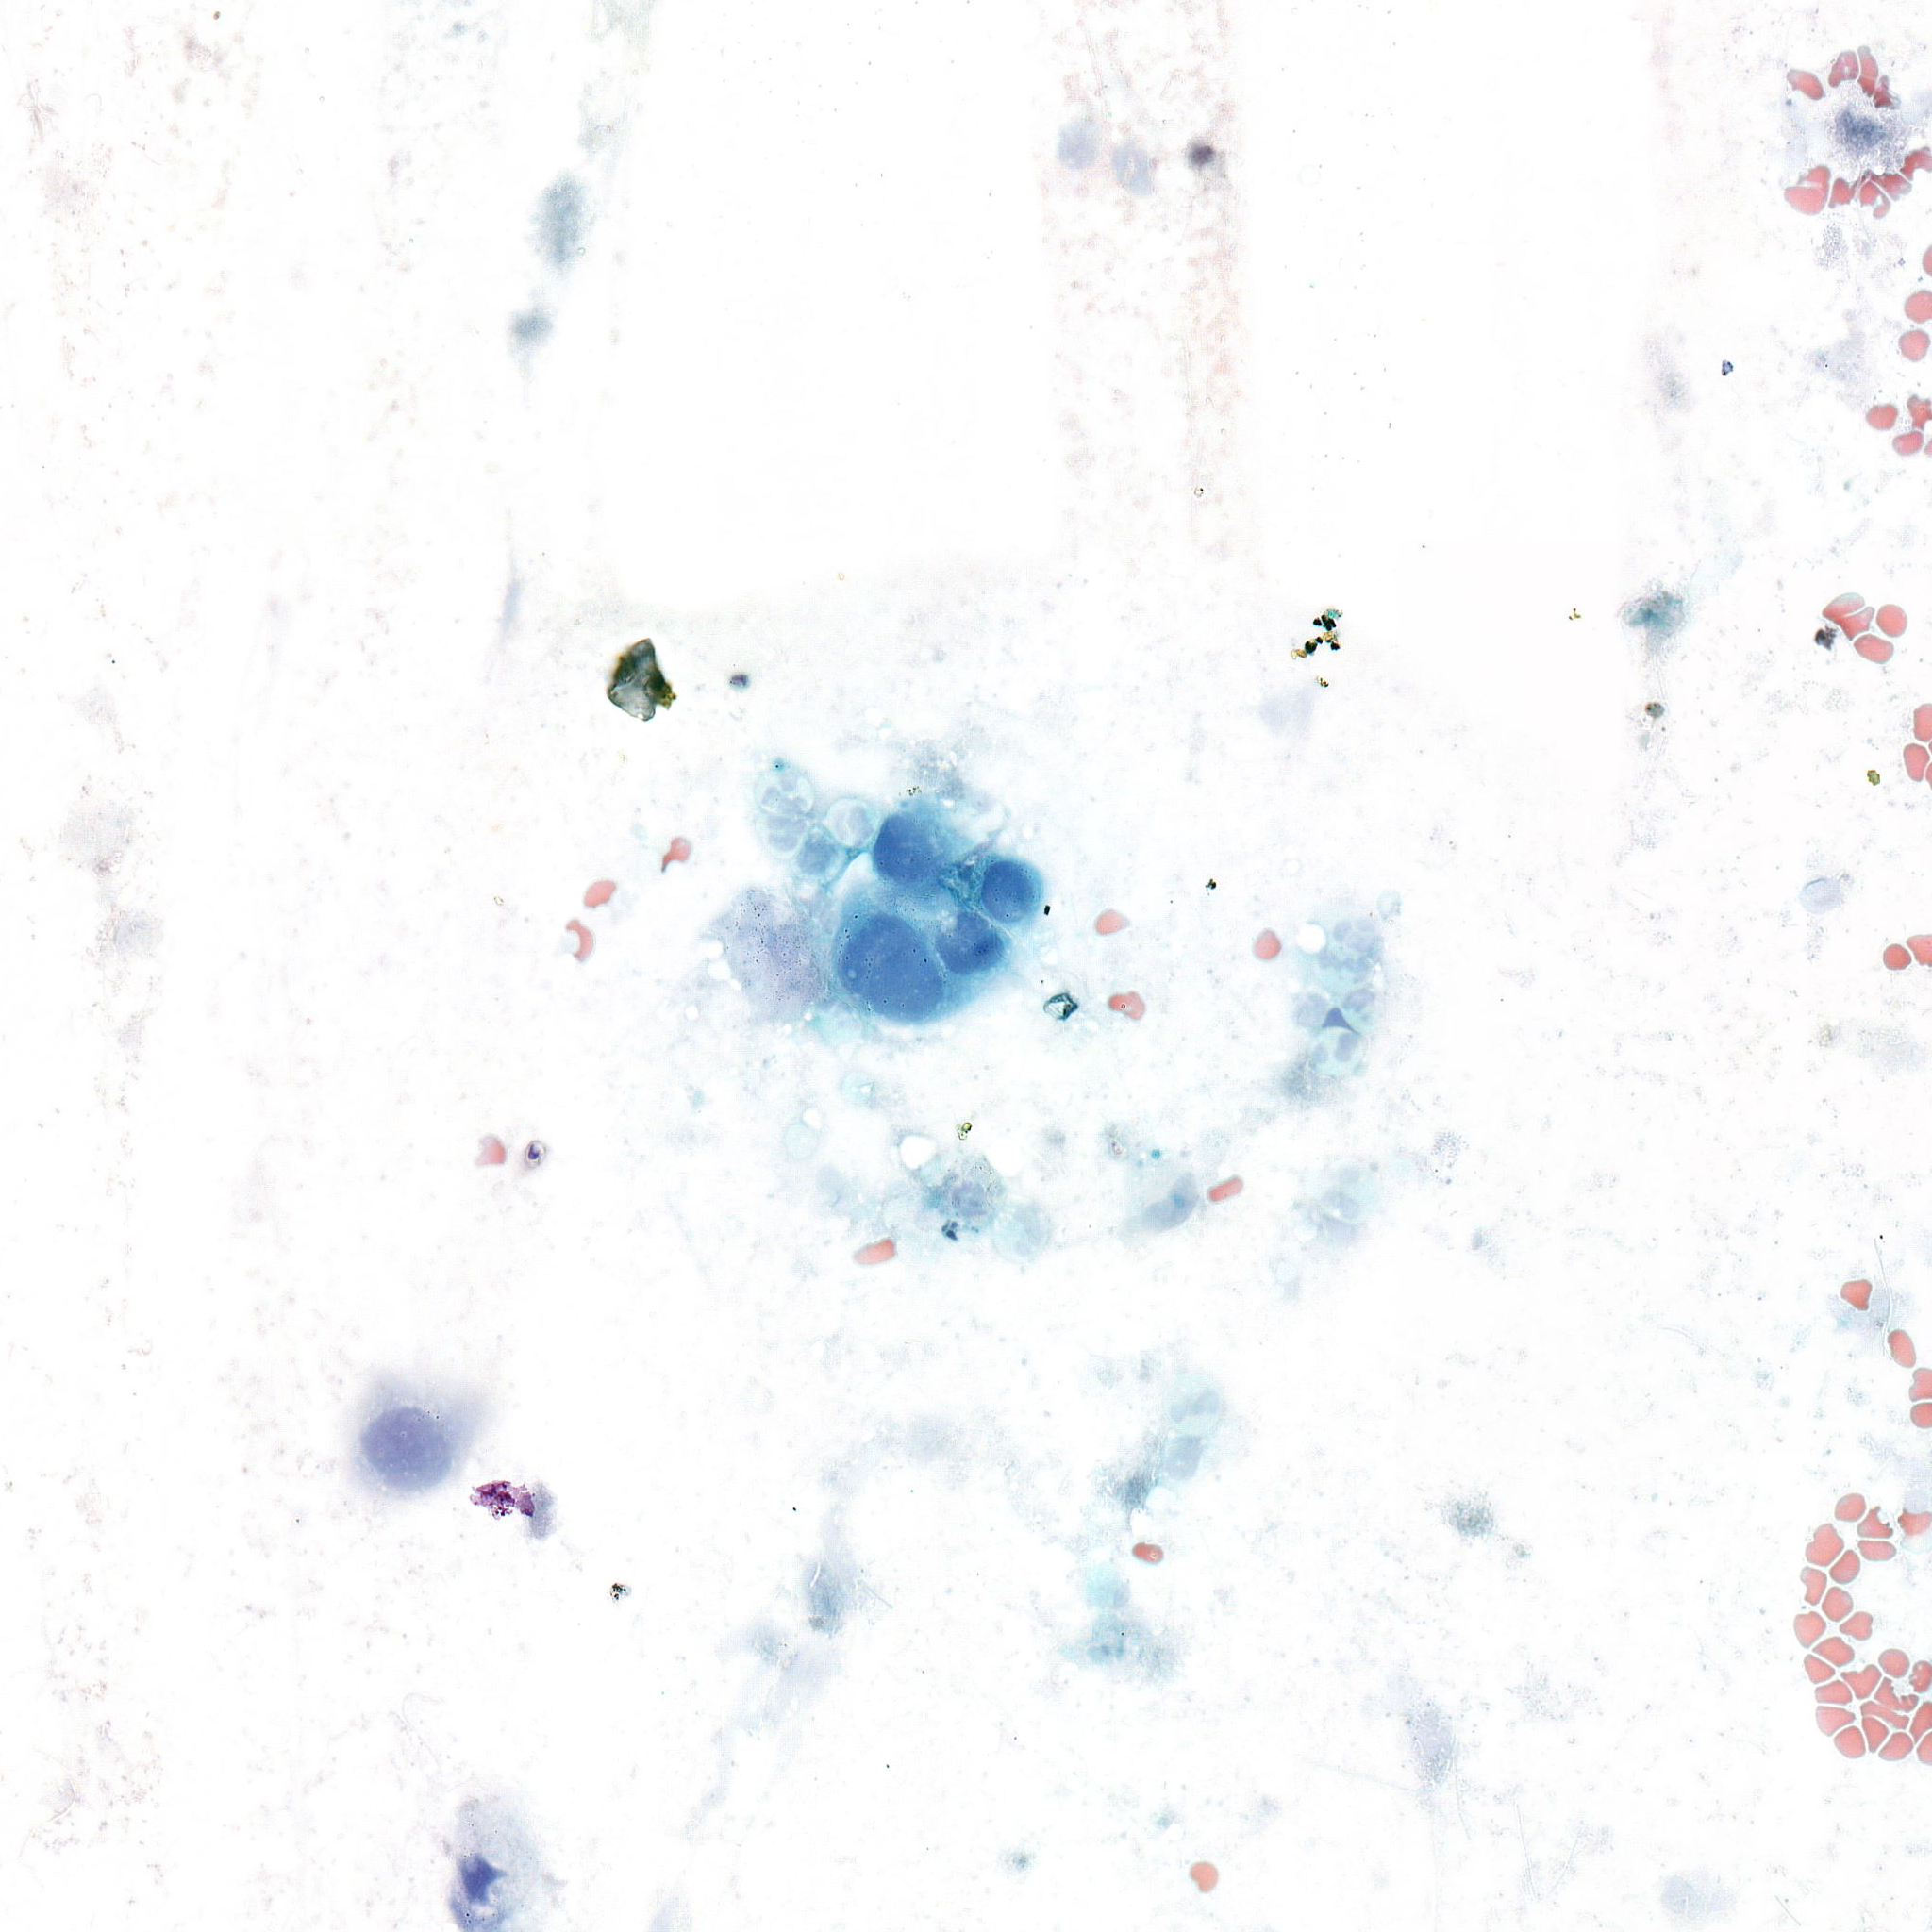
Oral brush cytology, Papanicolaou stain.
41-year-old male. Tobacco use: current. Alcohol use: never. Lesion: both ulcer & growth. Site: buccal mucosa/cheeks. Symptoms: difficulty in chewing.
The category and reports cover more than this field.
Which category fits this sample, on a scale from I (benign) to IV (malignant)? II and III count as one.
Category II or III: mild changes up to atypical or suspicious cells, not definitely malignant.
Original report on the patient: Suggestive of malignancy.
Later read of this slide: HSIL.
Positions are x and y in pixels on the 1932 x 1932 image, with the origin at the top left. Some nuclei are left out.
Nuclei: x=1009, y=891; x=972, y=945; x=894, y=966